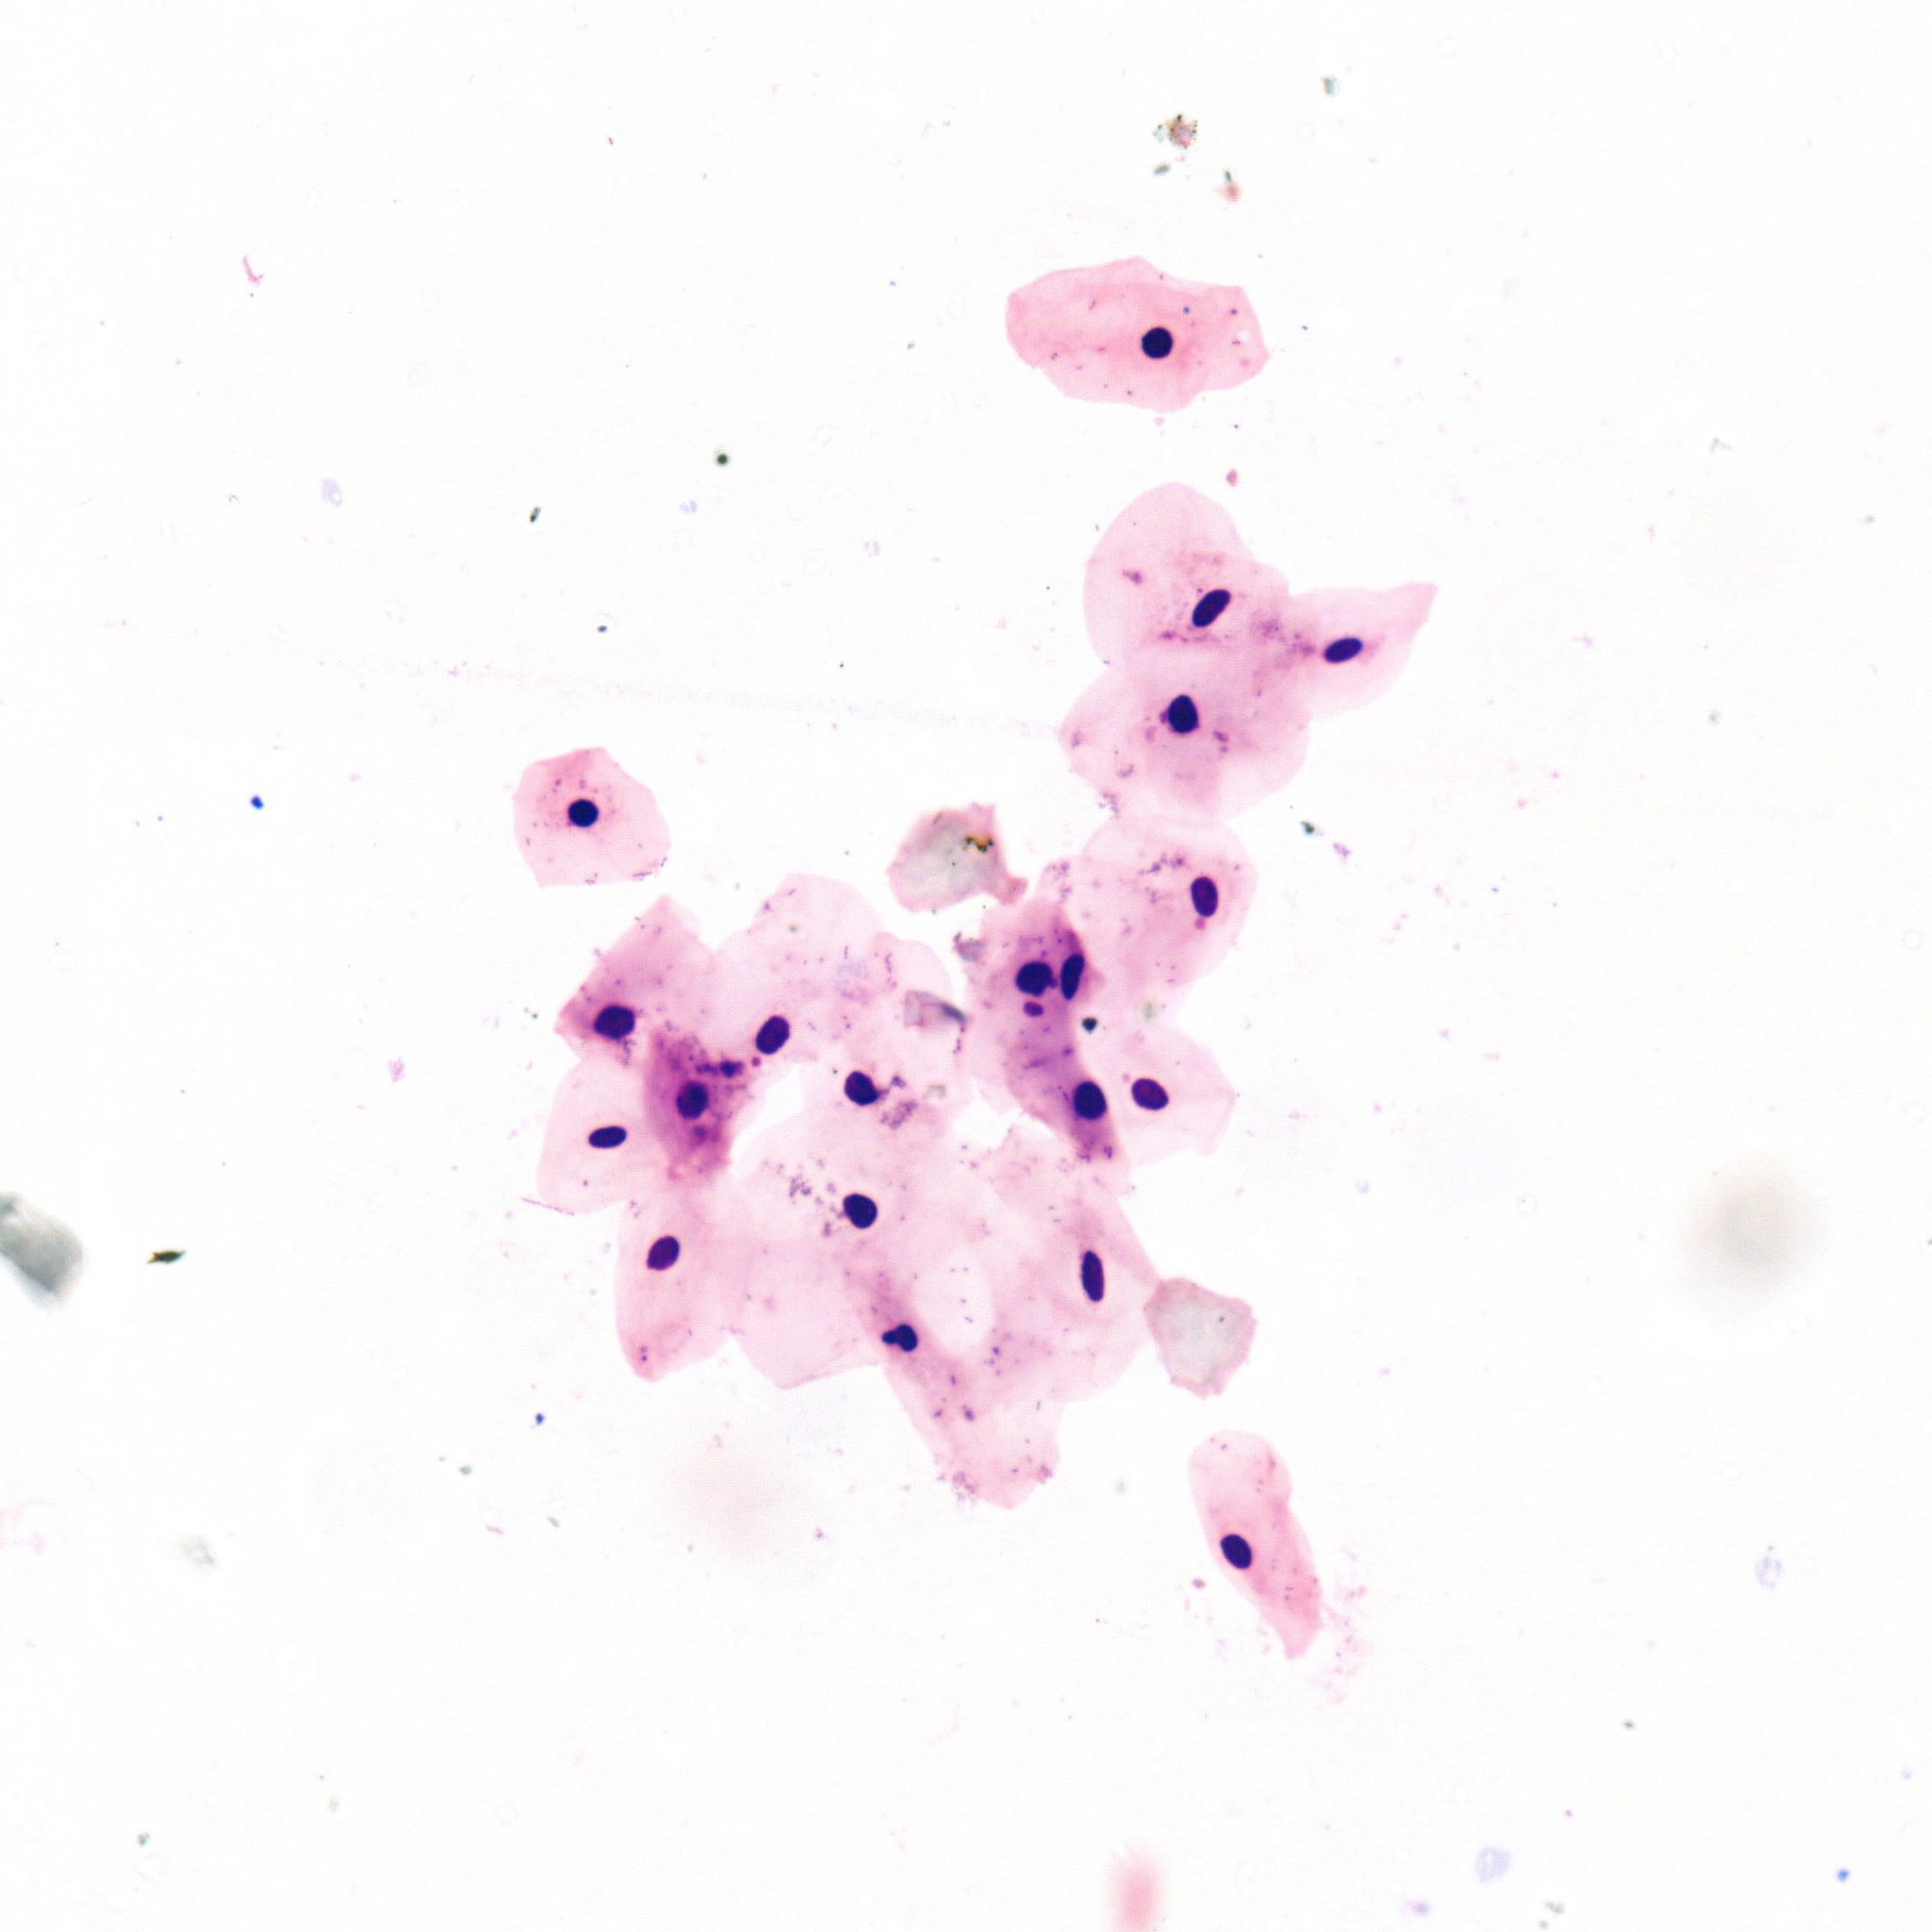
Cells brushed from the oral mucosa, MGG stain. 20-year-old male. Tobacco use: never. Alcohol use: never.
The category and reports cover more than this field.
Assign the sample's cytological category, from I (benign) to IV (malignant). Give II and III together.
Category I: benign squamous cells without atypia.
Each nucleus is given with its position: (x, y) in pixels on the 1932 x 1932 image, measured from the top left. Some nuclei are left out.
Nuclei: (1158, 343); (1211, 608); (1343, 650); (1182, 714); (583, 813); (1204, 899); (1073, 976); (1035, 979); (614, 1022); (772, 1036); (863, 1088); (1149, 1095); (693, 1099); (1090, 1101); (608, 1137); (859, 1211); (663, 1254); (1092, 1276); (1236, 1551)
Patient's initial cytology report: Normal.
Review of this slide: Normal.